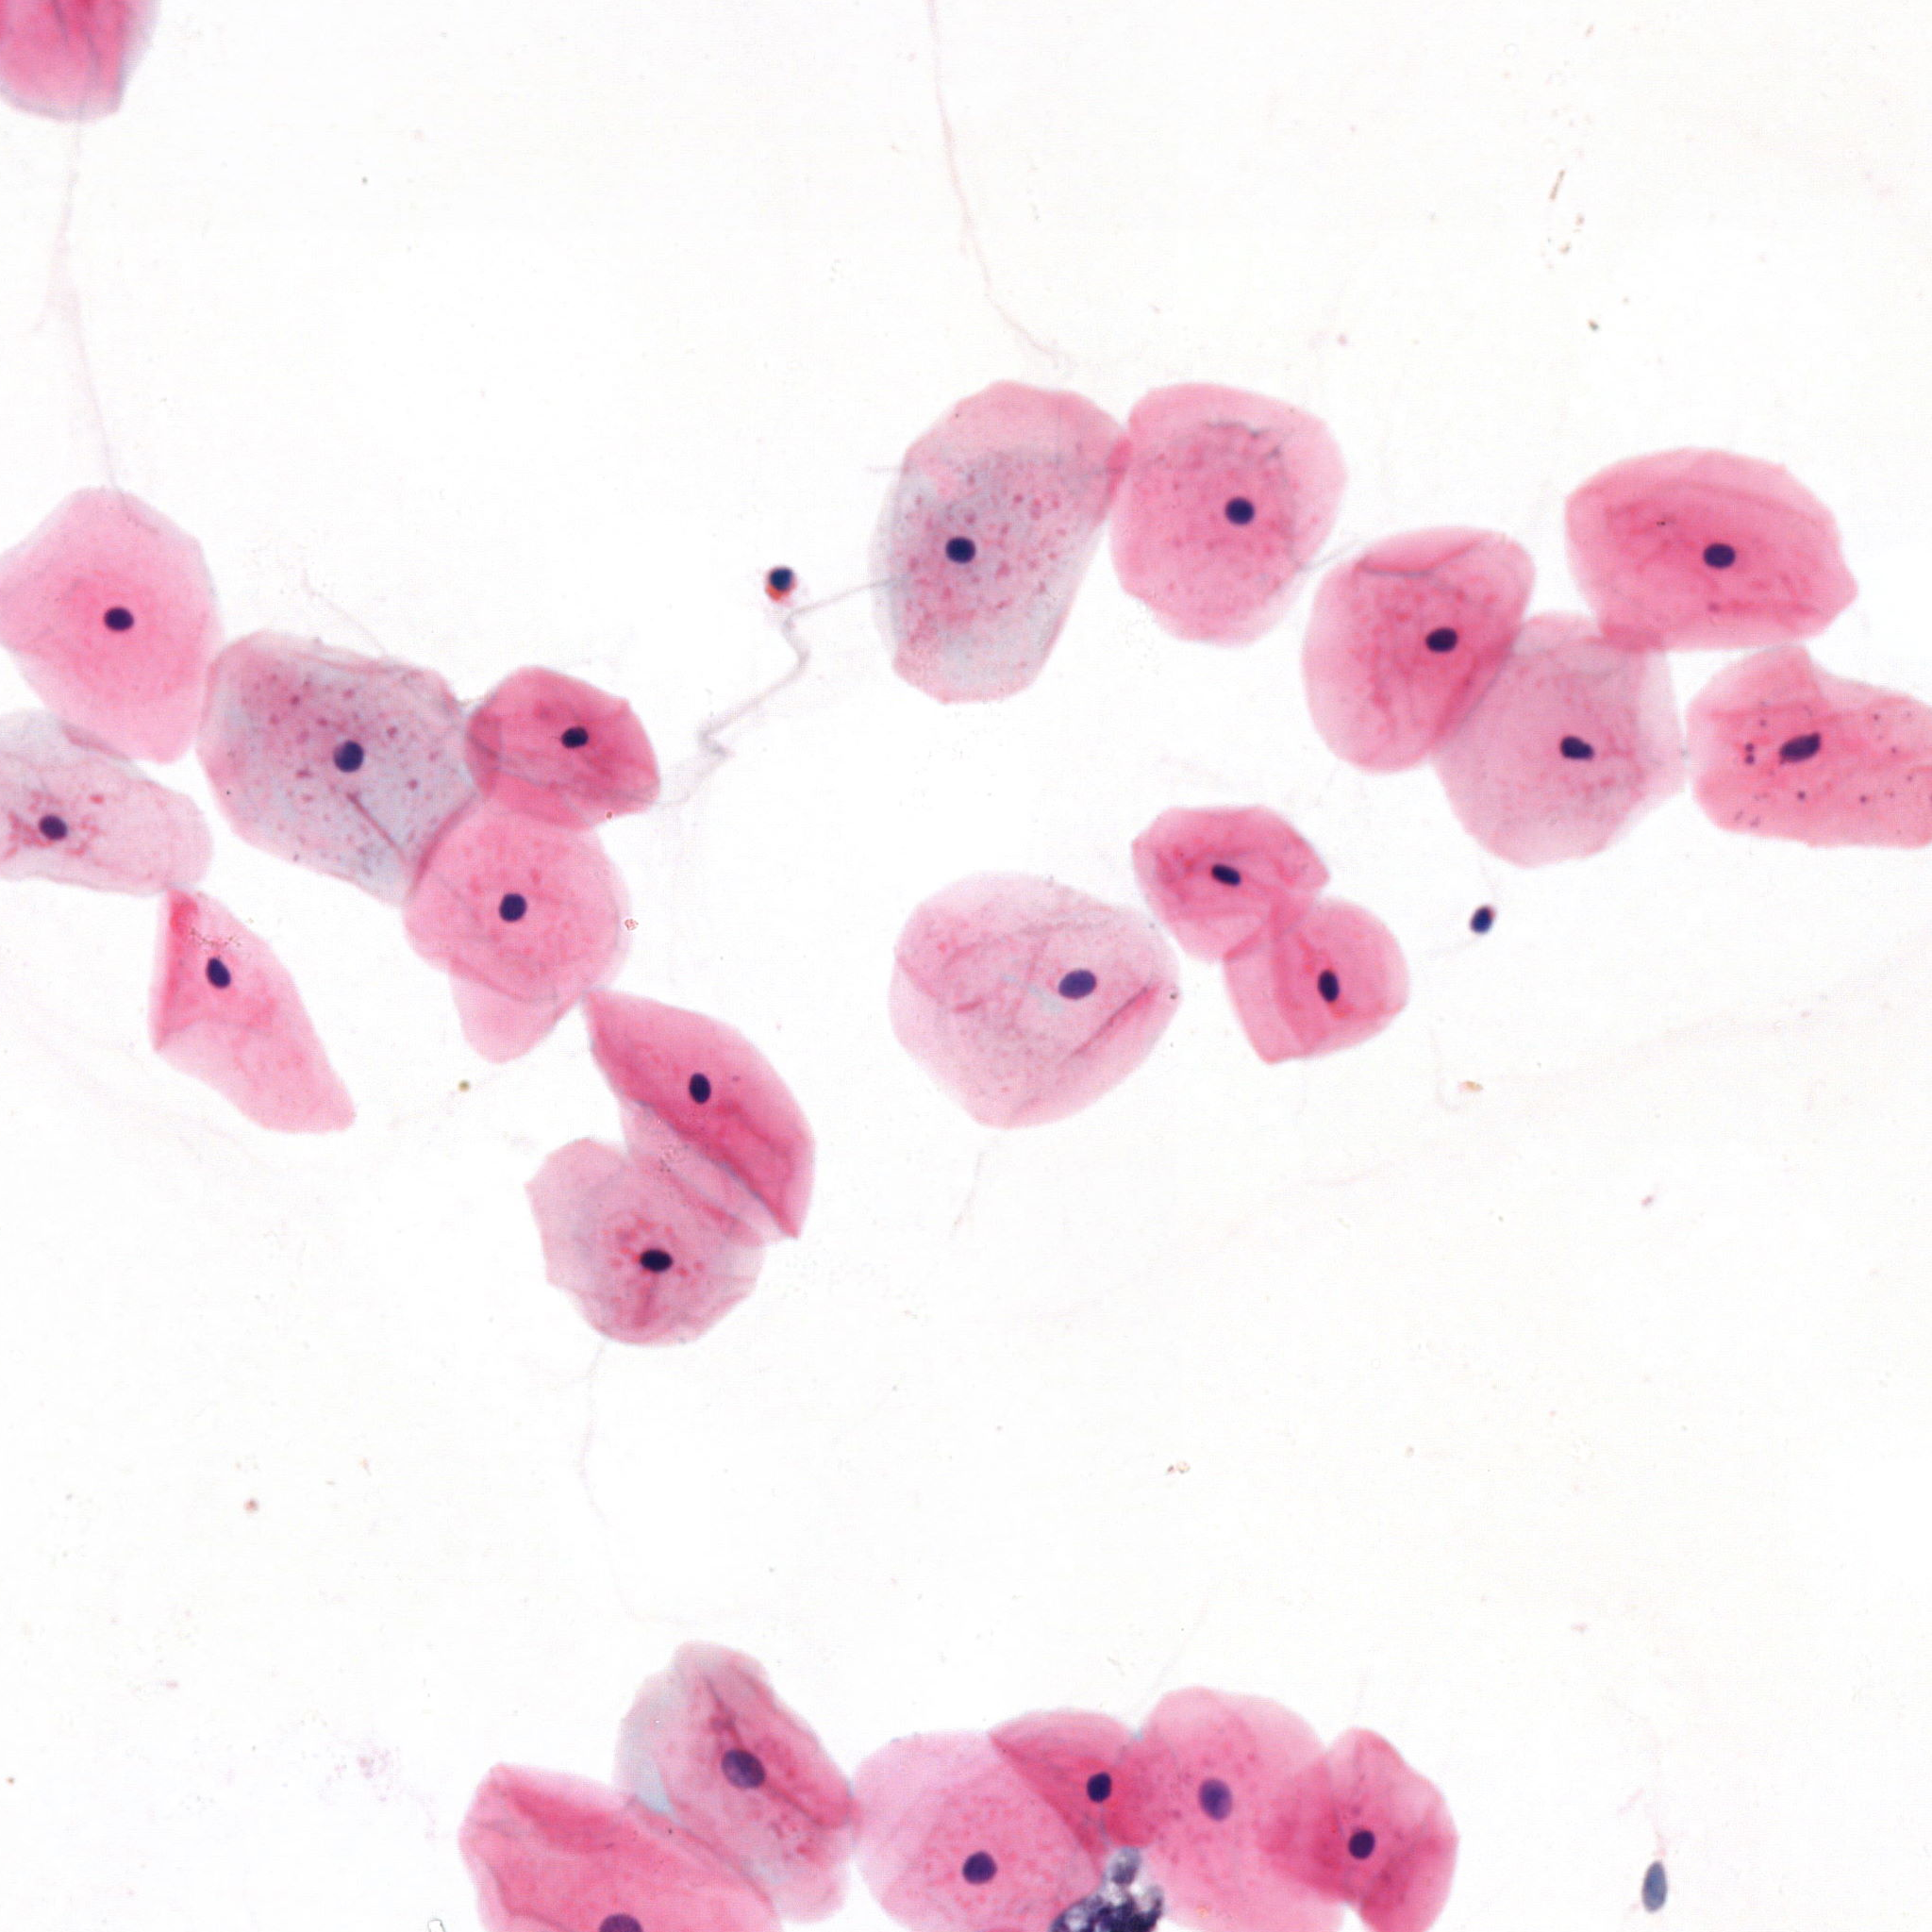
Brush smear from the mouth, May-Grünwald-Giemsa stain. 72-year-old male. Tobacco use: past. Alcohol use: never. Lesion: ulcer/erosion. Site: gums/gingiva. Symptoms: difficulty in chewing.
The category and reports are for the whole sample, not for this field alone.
Cytological category of the sample: I of IV, benign squamous cells without atypia.
First report, for the patient: Normal.
Second report, for this slide: NILM.
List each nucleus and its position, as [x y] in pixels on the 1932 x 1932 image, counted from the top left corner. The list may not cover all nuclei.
Nuclei: [1239 512]; [960 550]; [1718 556]; [119 618]; [1442 640]; [574 738]; [1576 748]; [1801 748]; [349 756]; [53 828]; [1226 876]; [512 907]; [219 973]; [1077 985]; [1329 987]; [700 1089]; [656 1260]; [742 1769]; [1099 1787]; [1215 1799]; [1362 1845]; [979 1868]; [621 1923]